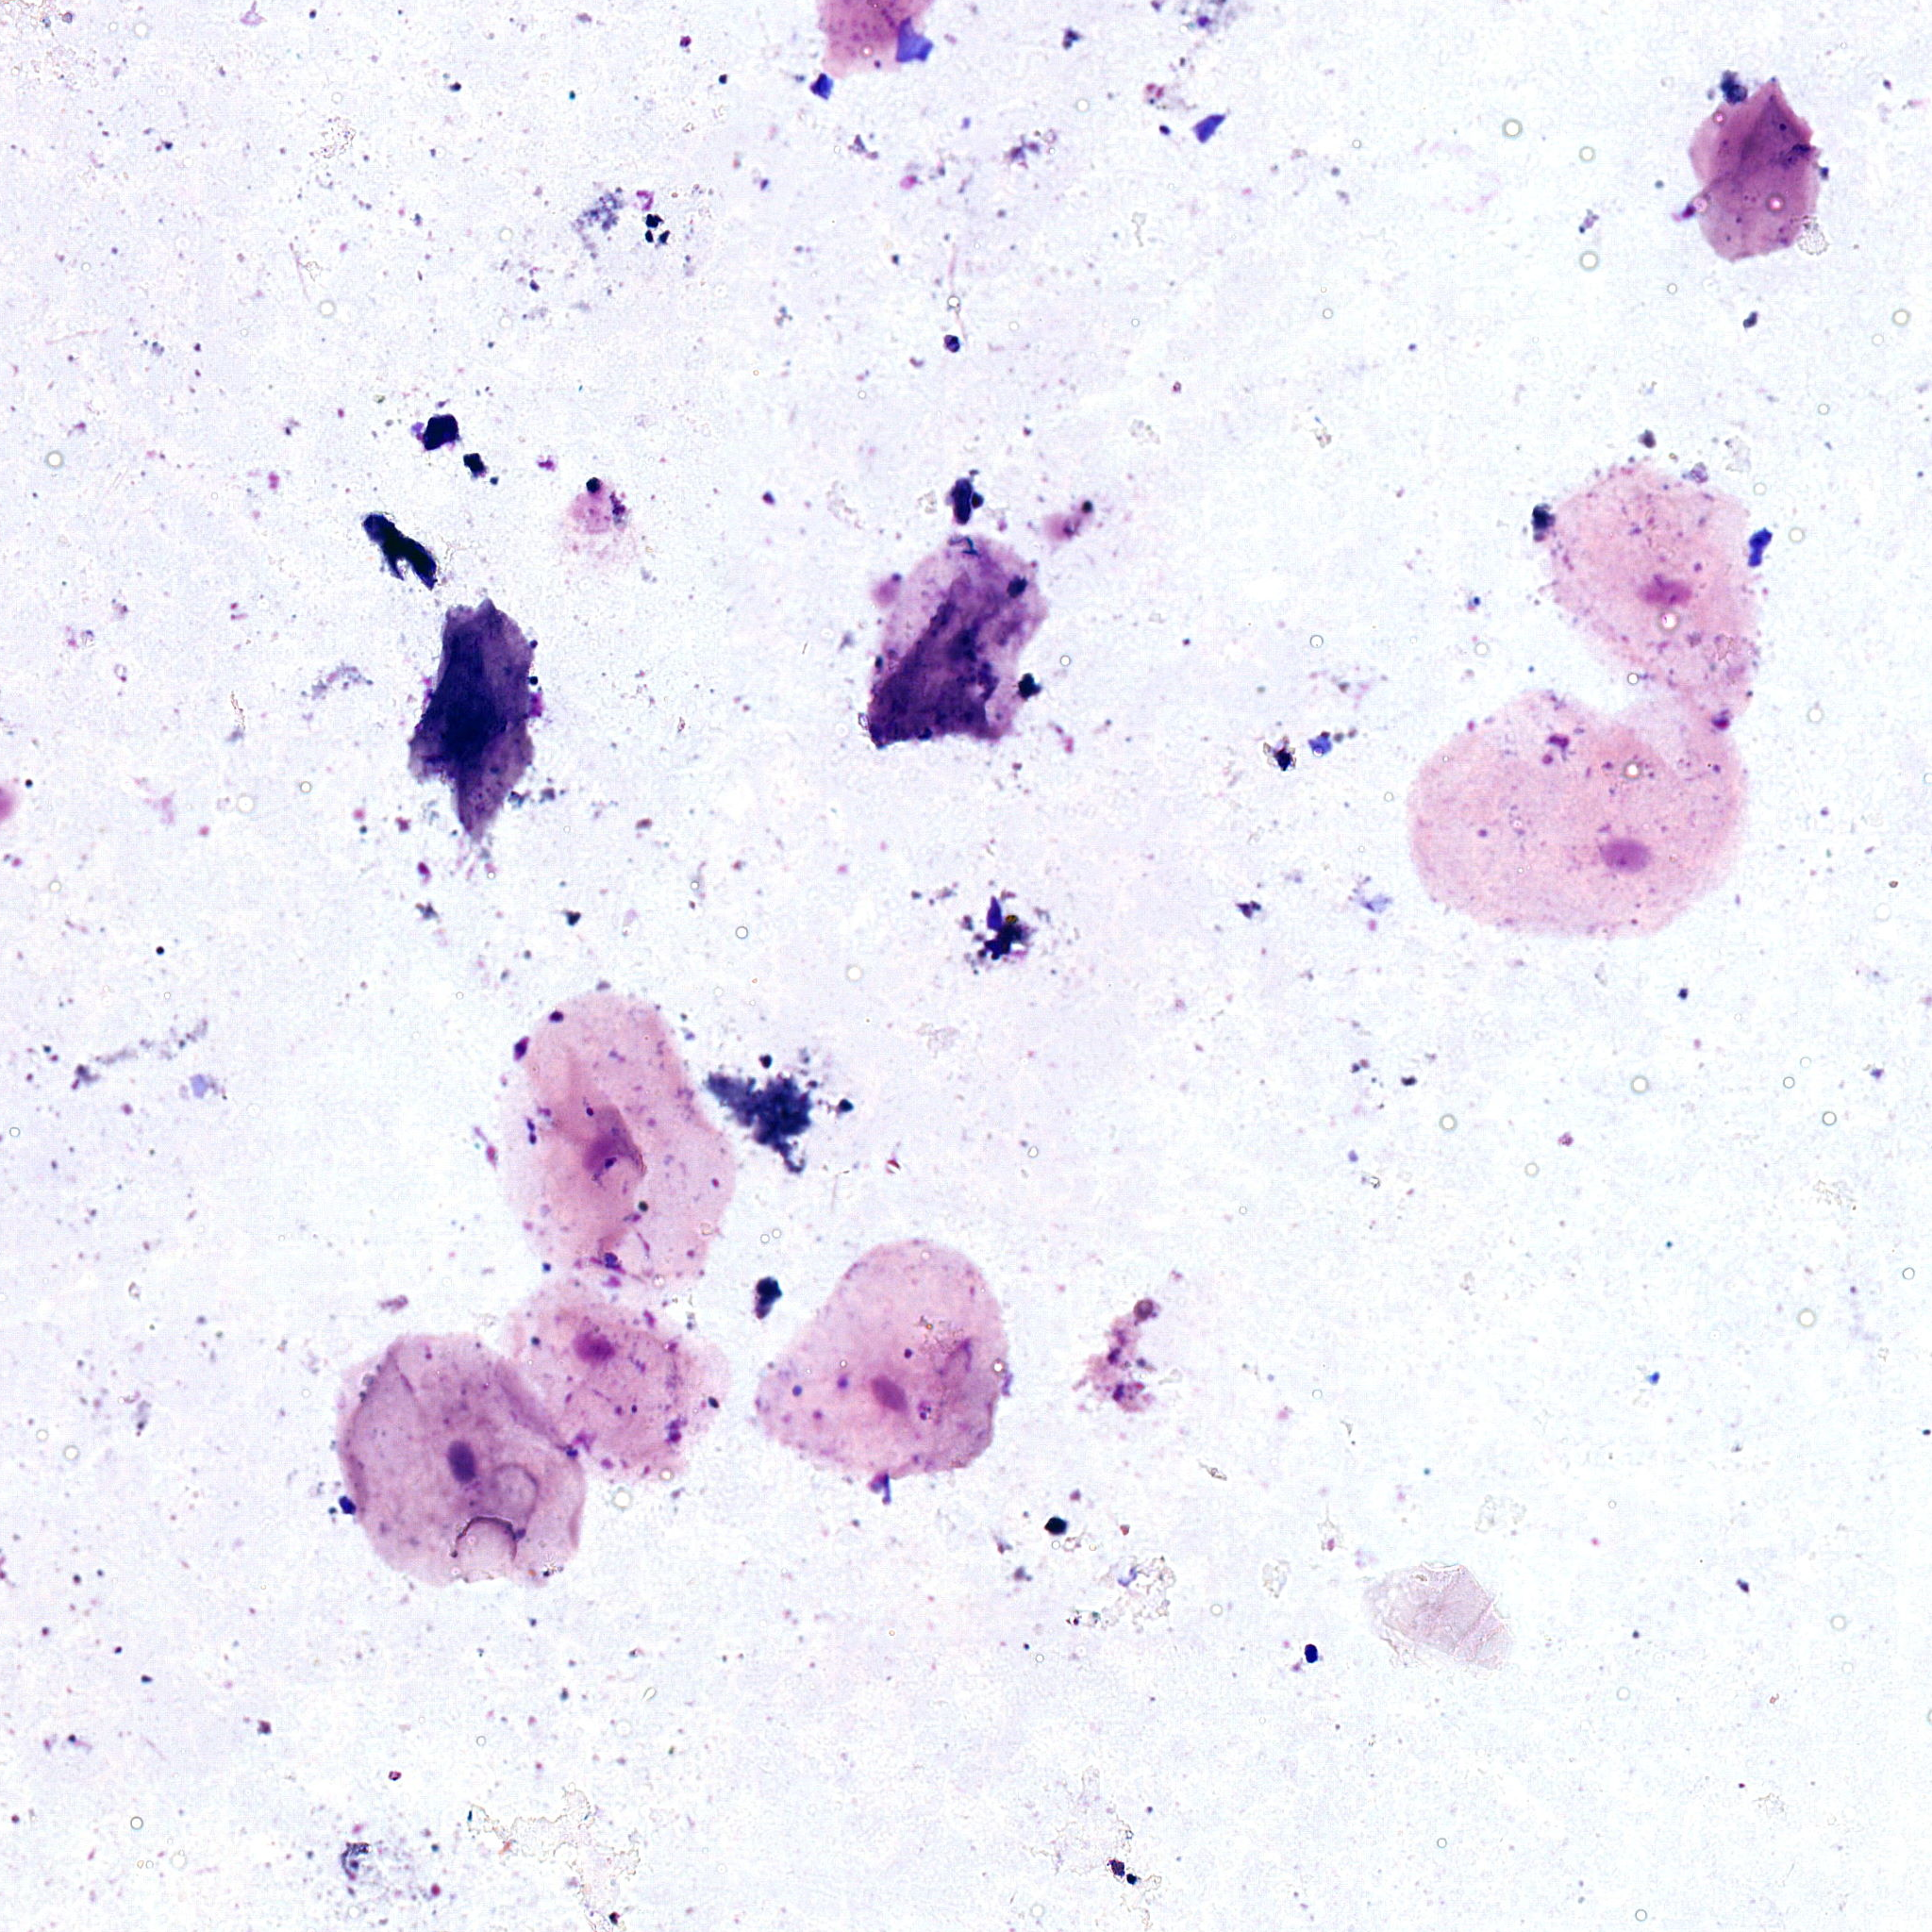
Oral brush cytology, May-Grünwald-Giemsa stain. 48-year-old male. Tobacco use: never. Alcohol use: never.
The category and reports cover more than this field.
The sample was graded category I on a scale from I to IV: normal or benign squamous epithelial cells, no cytological atypia.
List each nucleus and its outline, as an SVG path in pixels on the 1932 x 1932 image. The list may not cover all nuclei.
- d="M1783 158V167L1790 169L1810 154L1811 147L1807 143L1797 142L1786 152Z": nucleus
- d="M1641 592V598L1645 601L1669 605L1677 608H1687L1690 601V585L1682 581L1652 577L1650 583Z": nucleus
- d="M1602 847V858L1605 864L1611 872L1617 874L1637 875L1652 868L1653 853L1649 844L1644 841L1636 839L1619 838L1605 842Z": nucleus
- d="M583 1158V1166L588 1171L592 1173L601 1172L620 1153L622 1143L612 1135H603L591 1143Z": nucleus
- d="M575 1338V1350L579 1357L588 1365H598L608 1362L614 1356L612 1342L600 1332L581 1331Z": nucleus
- d="M873 1376V1390L877 1400L885 1407L897 1412L906 1410L907 1398L905 1397L903 1388L889 1375L876 1374Z": nucleus
- d="M447 1447V1463L453 1476L460 1485H467L474 1474L475 1455L473 1447L465 1441H451Z": nucleus
Original report on the patient: Normal.
Later read of this slide: NILM.